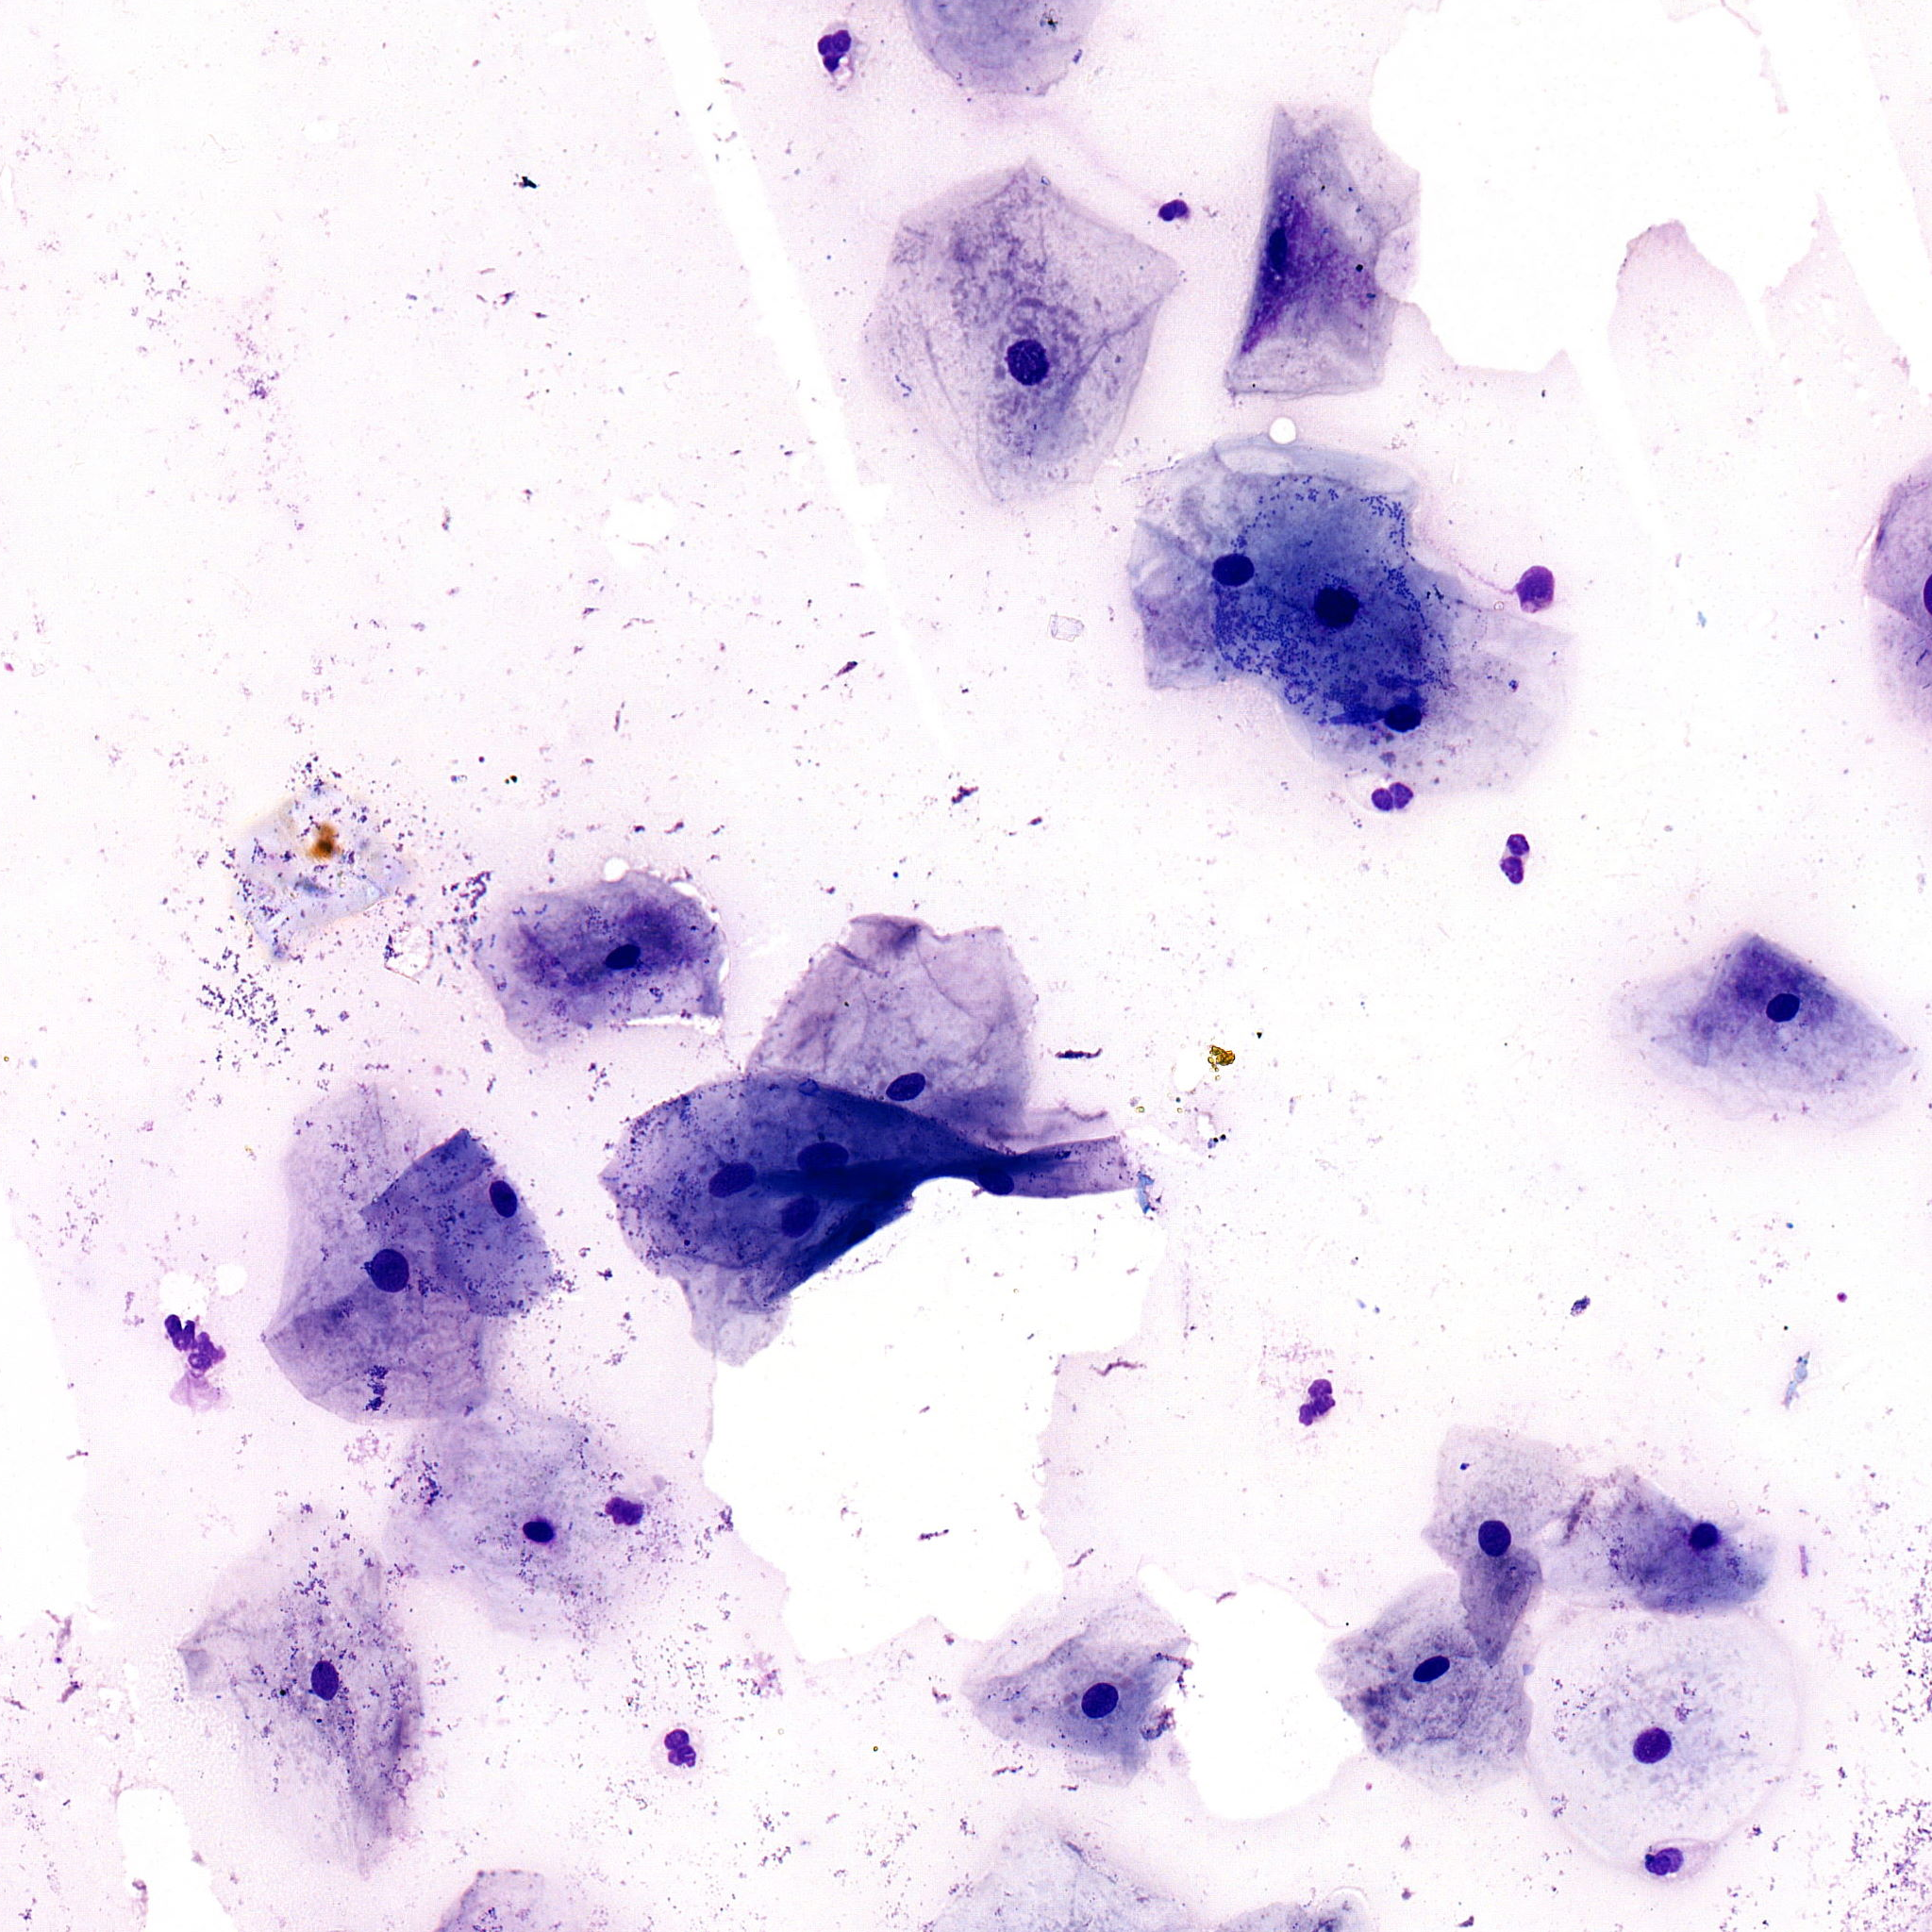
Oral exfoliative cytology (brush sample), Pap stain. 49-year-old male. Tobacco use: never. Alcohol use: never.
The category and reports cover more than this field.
The sample was graded category I on a scale from I to IV: normal or benign squamous epithelial cells, no cytological atypia.
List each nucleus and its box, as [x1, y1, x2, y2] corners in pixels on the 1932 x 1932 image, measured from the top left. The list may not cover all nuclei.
Nuclei: [1007, 339, 1048, 385]; [1212, 554, 1253, 585]; [1315, 587, 1357, 629]; [1383, 706, 1423, 733]; [605, 944, 640, 968]; [1767, 993, 1800, 1023]; [886, 1072, 924, 1101]; [797, 1143, 848, 1174]; [708, 1162, 757, 1198]; [489, 1182, 517, 1218]; [364, 1249, 409, 1292]; [523, 1523, 552, 1541]; [1690, 1523, 1720, 1550]; [1478, 1521, 1511, 1556]; [1413, 1656, 1451, 1682]; [311, 1661, 339, 1700]; [1081, 1683, 1119, 1720]; [1632, 1728, 1672, 1764]
Original report on the patient: Normal.
Later read of this slide: NILM.